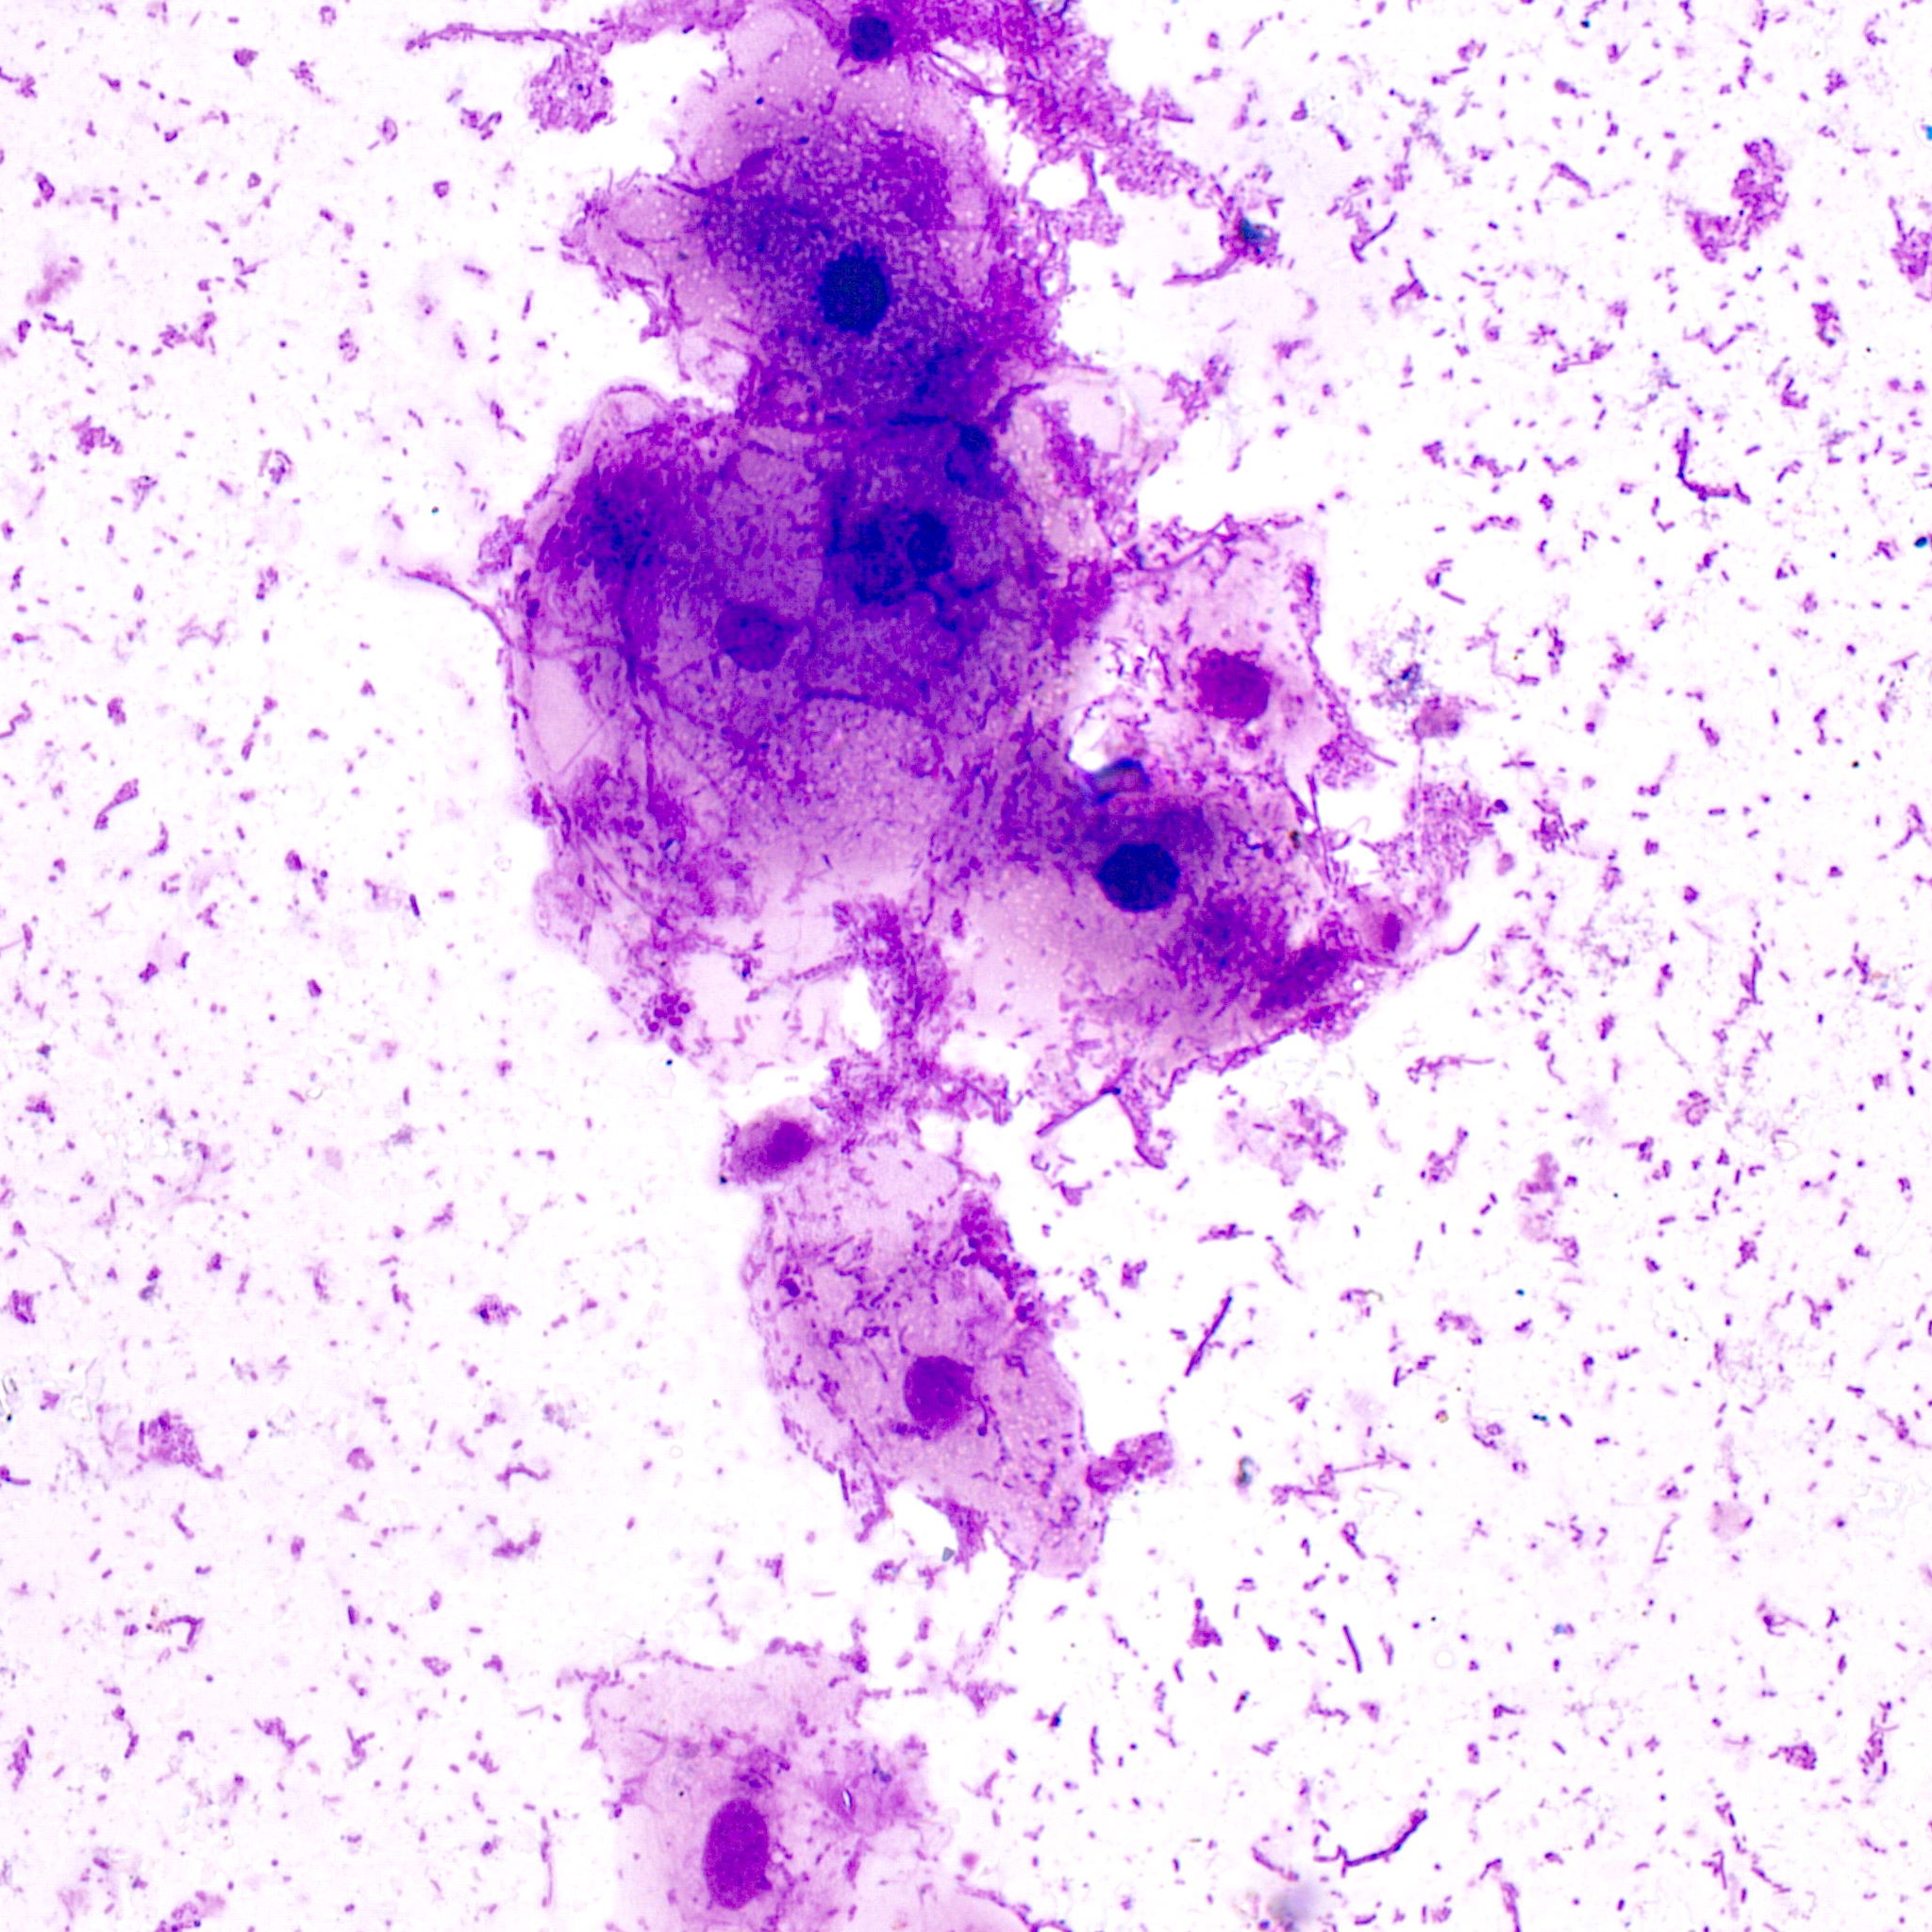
Brush smear from the mouth, May-Grünwald-Giemsa stain.
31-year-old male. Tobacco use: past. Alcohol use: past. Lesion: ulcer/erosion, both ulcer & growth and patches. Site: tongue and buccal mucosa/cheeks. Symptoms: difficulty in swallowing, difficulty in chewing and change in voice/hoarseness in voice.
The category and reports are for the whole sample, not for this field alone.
Cytological category of the sample: II or III of IV, mild changes up to atypical or suspicious cells, not definitely malignant.
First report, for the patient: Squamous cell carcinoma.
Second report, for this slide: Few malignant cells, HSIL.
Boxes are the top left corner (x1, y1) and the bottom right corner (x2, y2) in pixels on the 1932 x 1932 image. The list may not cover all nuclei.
Nuclei: x1=849, y1=17, x2=891, y2=58; x1=820, y1=250, x2=889, y2=332; x1=842, y1=508, x2=953, y2=608; x1=717, y1=606, x2=800, y2=674; x1=1194, y1=651, x2=1270, y2=722; x1=1097, y1=845, x2=1179, y2=910; x1=906, y1=1360, x2=974, y2=1436; x1=703, y1=1801, x2=772, y2=1909